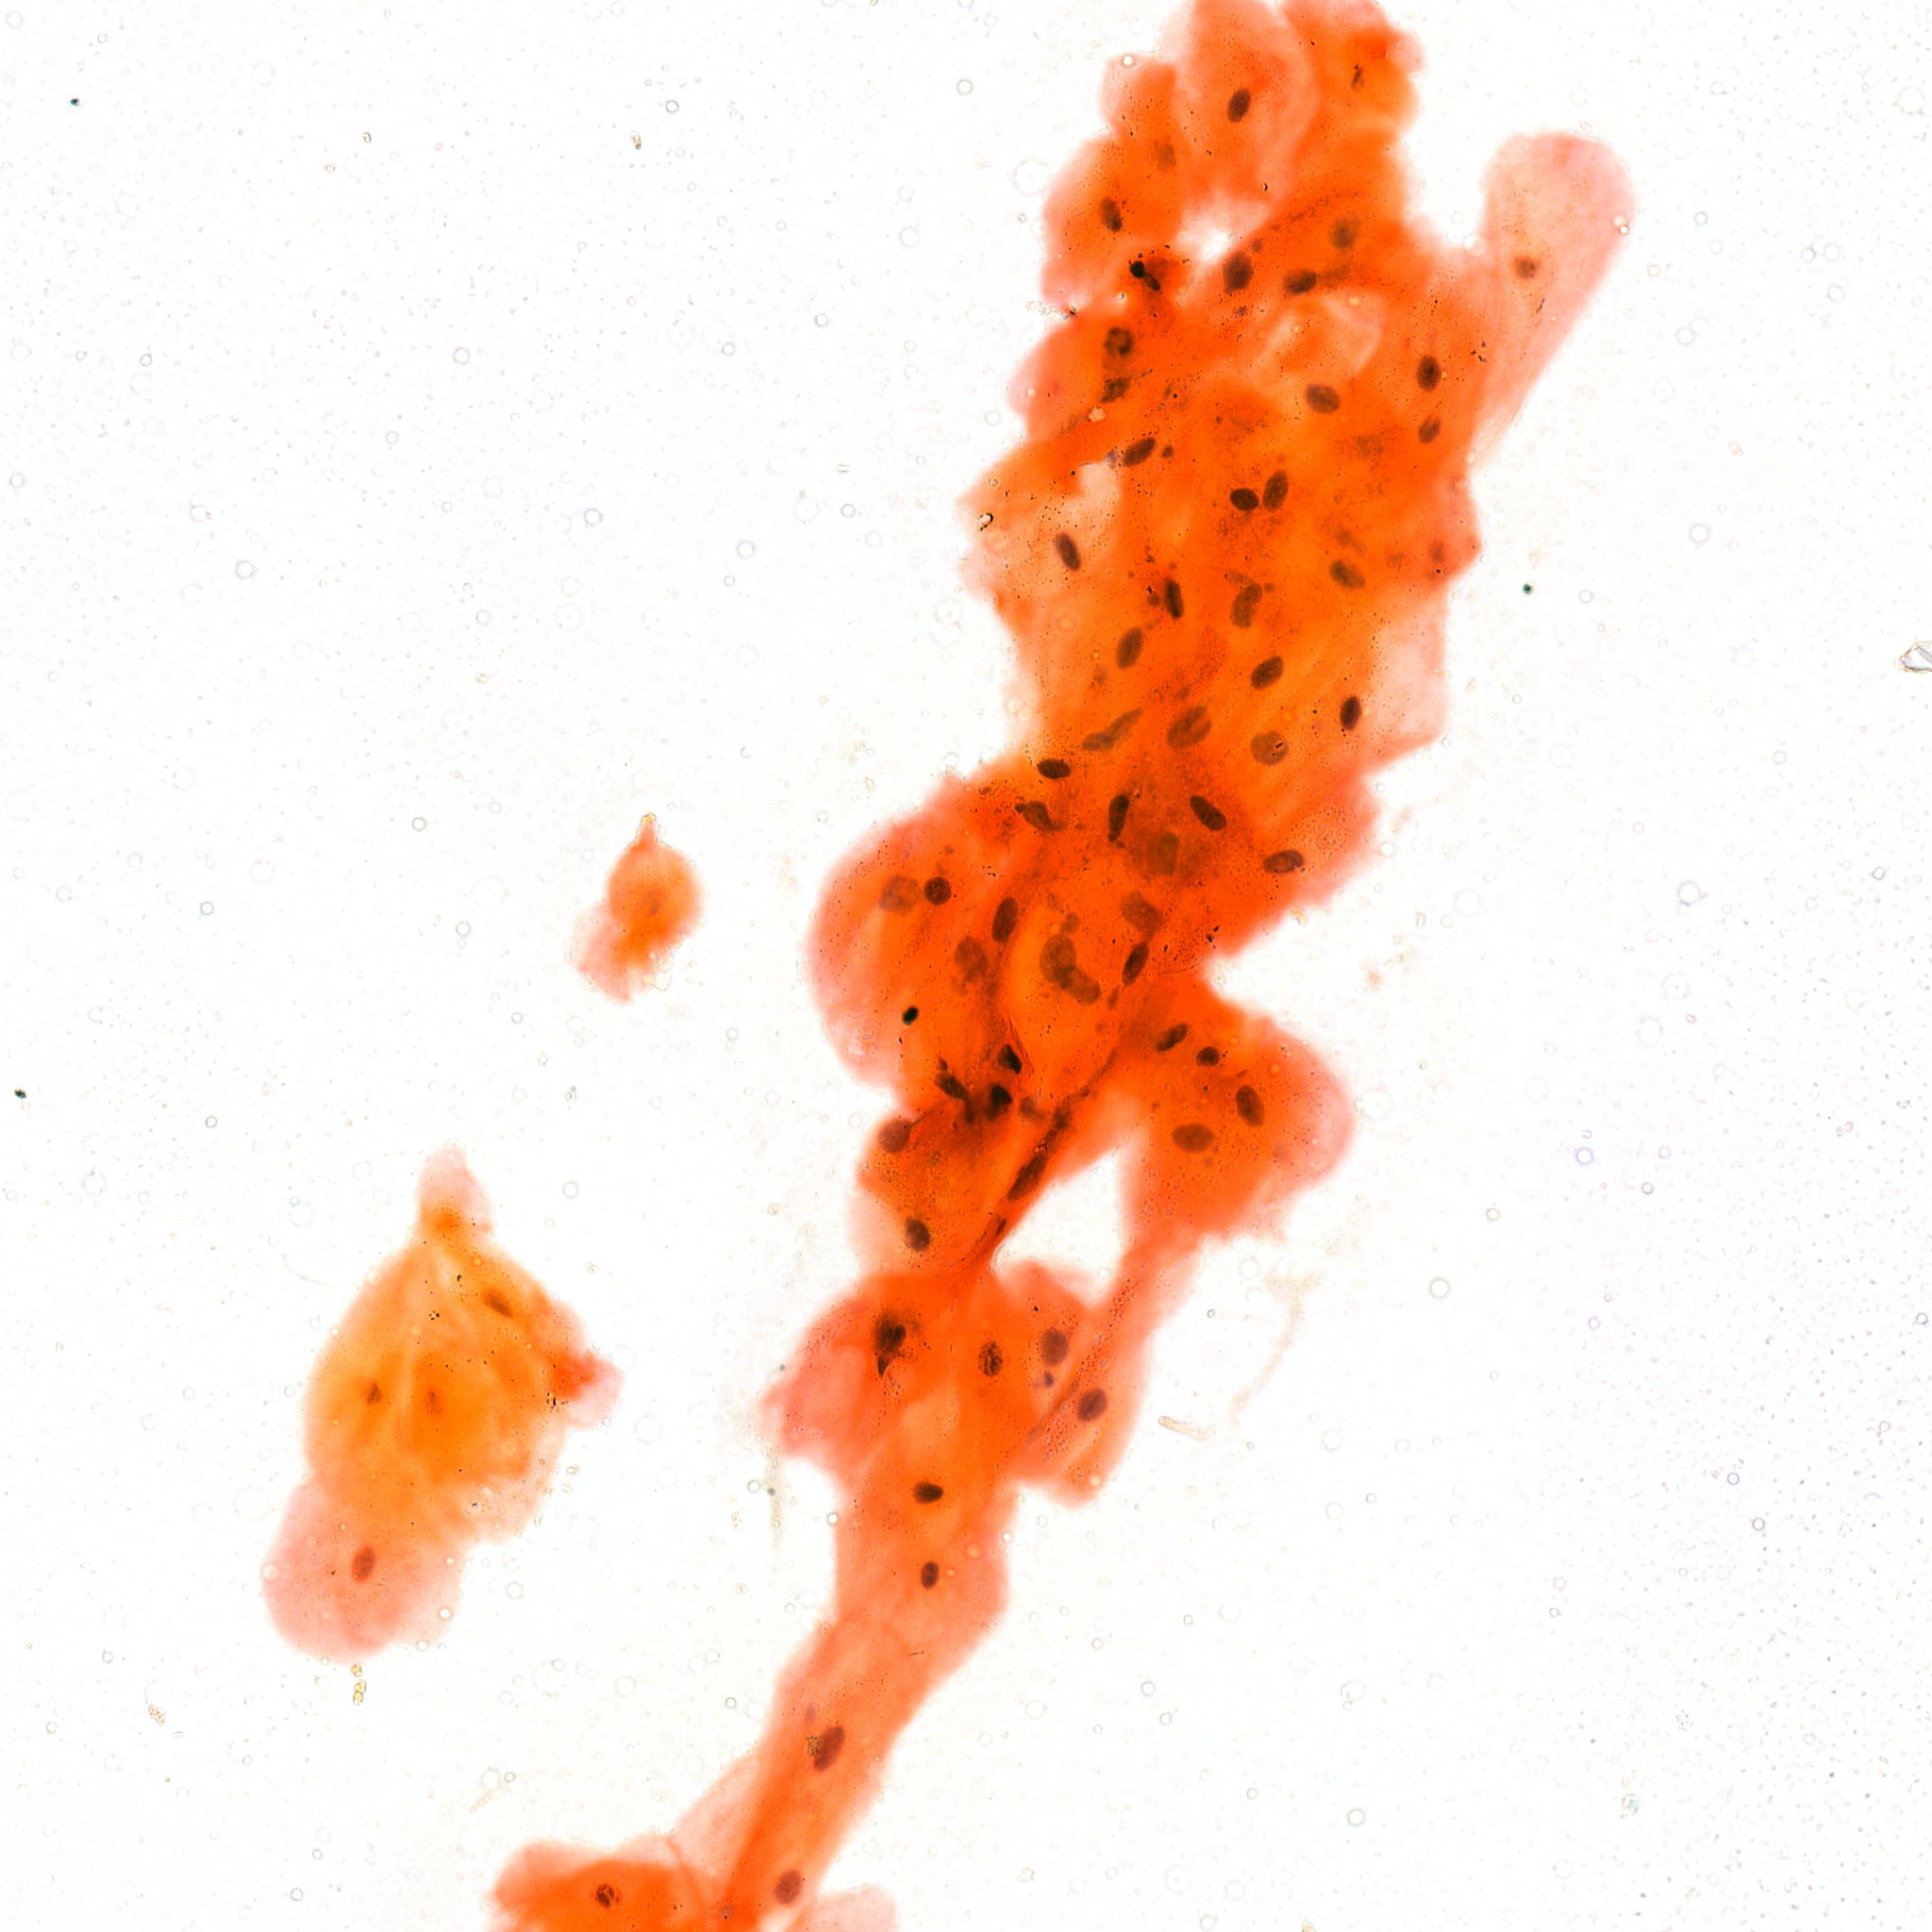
Oral brush cytology, Pap stain.
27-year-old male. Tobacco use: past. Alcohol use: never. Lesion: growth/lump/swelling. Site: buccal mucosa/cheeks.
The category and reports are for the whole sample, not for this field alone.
The sample was graded category I on a scale from I to IV: normal or benign squamous epithelial cells, no cytological atypia.
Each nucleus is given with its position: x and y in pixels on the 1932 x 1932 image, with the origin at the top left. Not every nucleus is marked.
Nuclei: x=1239, y=105; x=1112, y=216; x=1344, y=234; x=1238, y=272; x=1300, y=282; x=1429, y=373; x=1322, y=399; x=1429, y=429; x=1140, y=451; x=1274, y=491; x=1245, y=500; x=1067, y=551; x=1347, y=574; x=1246, y=604; x=1129, y=647; x=1266, y=672; x=1350, y=714; x=1188, y=727; x=1269, y=748; x=1054, y=768; x=1209, y=814; x=1037, y=815; x=1162, y=854; x=1283, y=861; x=938, y=890; x=900, y=893; x=1142, y=914; x=1005, y=920; x=971, y=959; x=1059, y=959; x=1082, y=987; x=1208, y=1057; x=1249, y=1105; x=894, y=1134; x=1193, y=1138; x=917, y=1234; x=1054, y=1346; x=991, y=1359; x=1092, y=1405; x=928, y=1492; x=364, y=1563; x=930, y=1574; x=825, y=1748; x=789, y=1887
Patient's initial cytology report: Normal.
Review of this slide: Normal, stain not good.